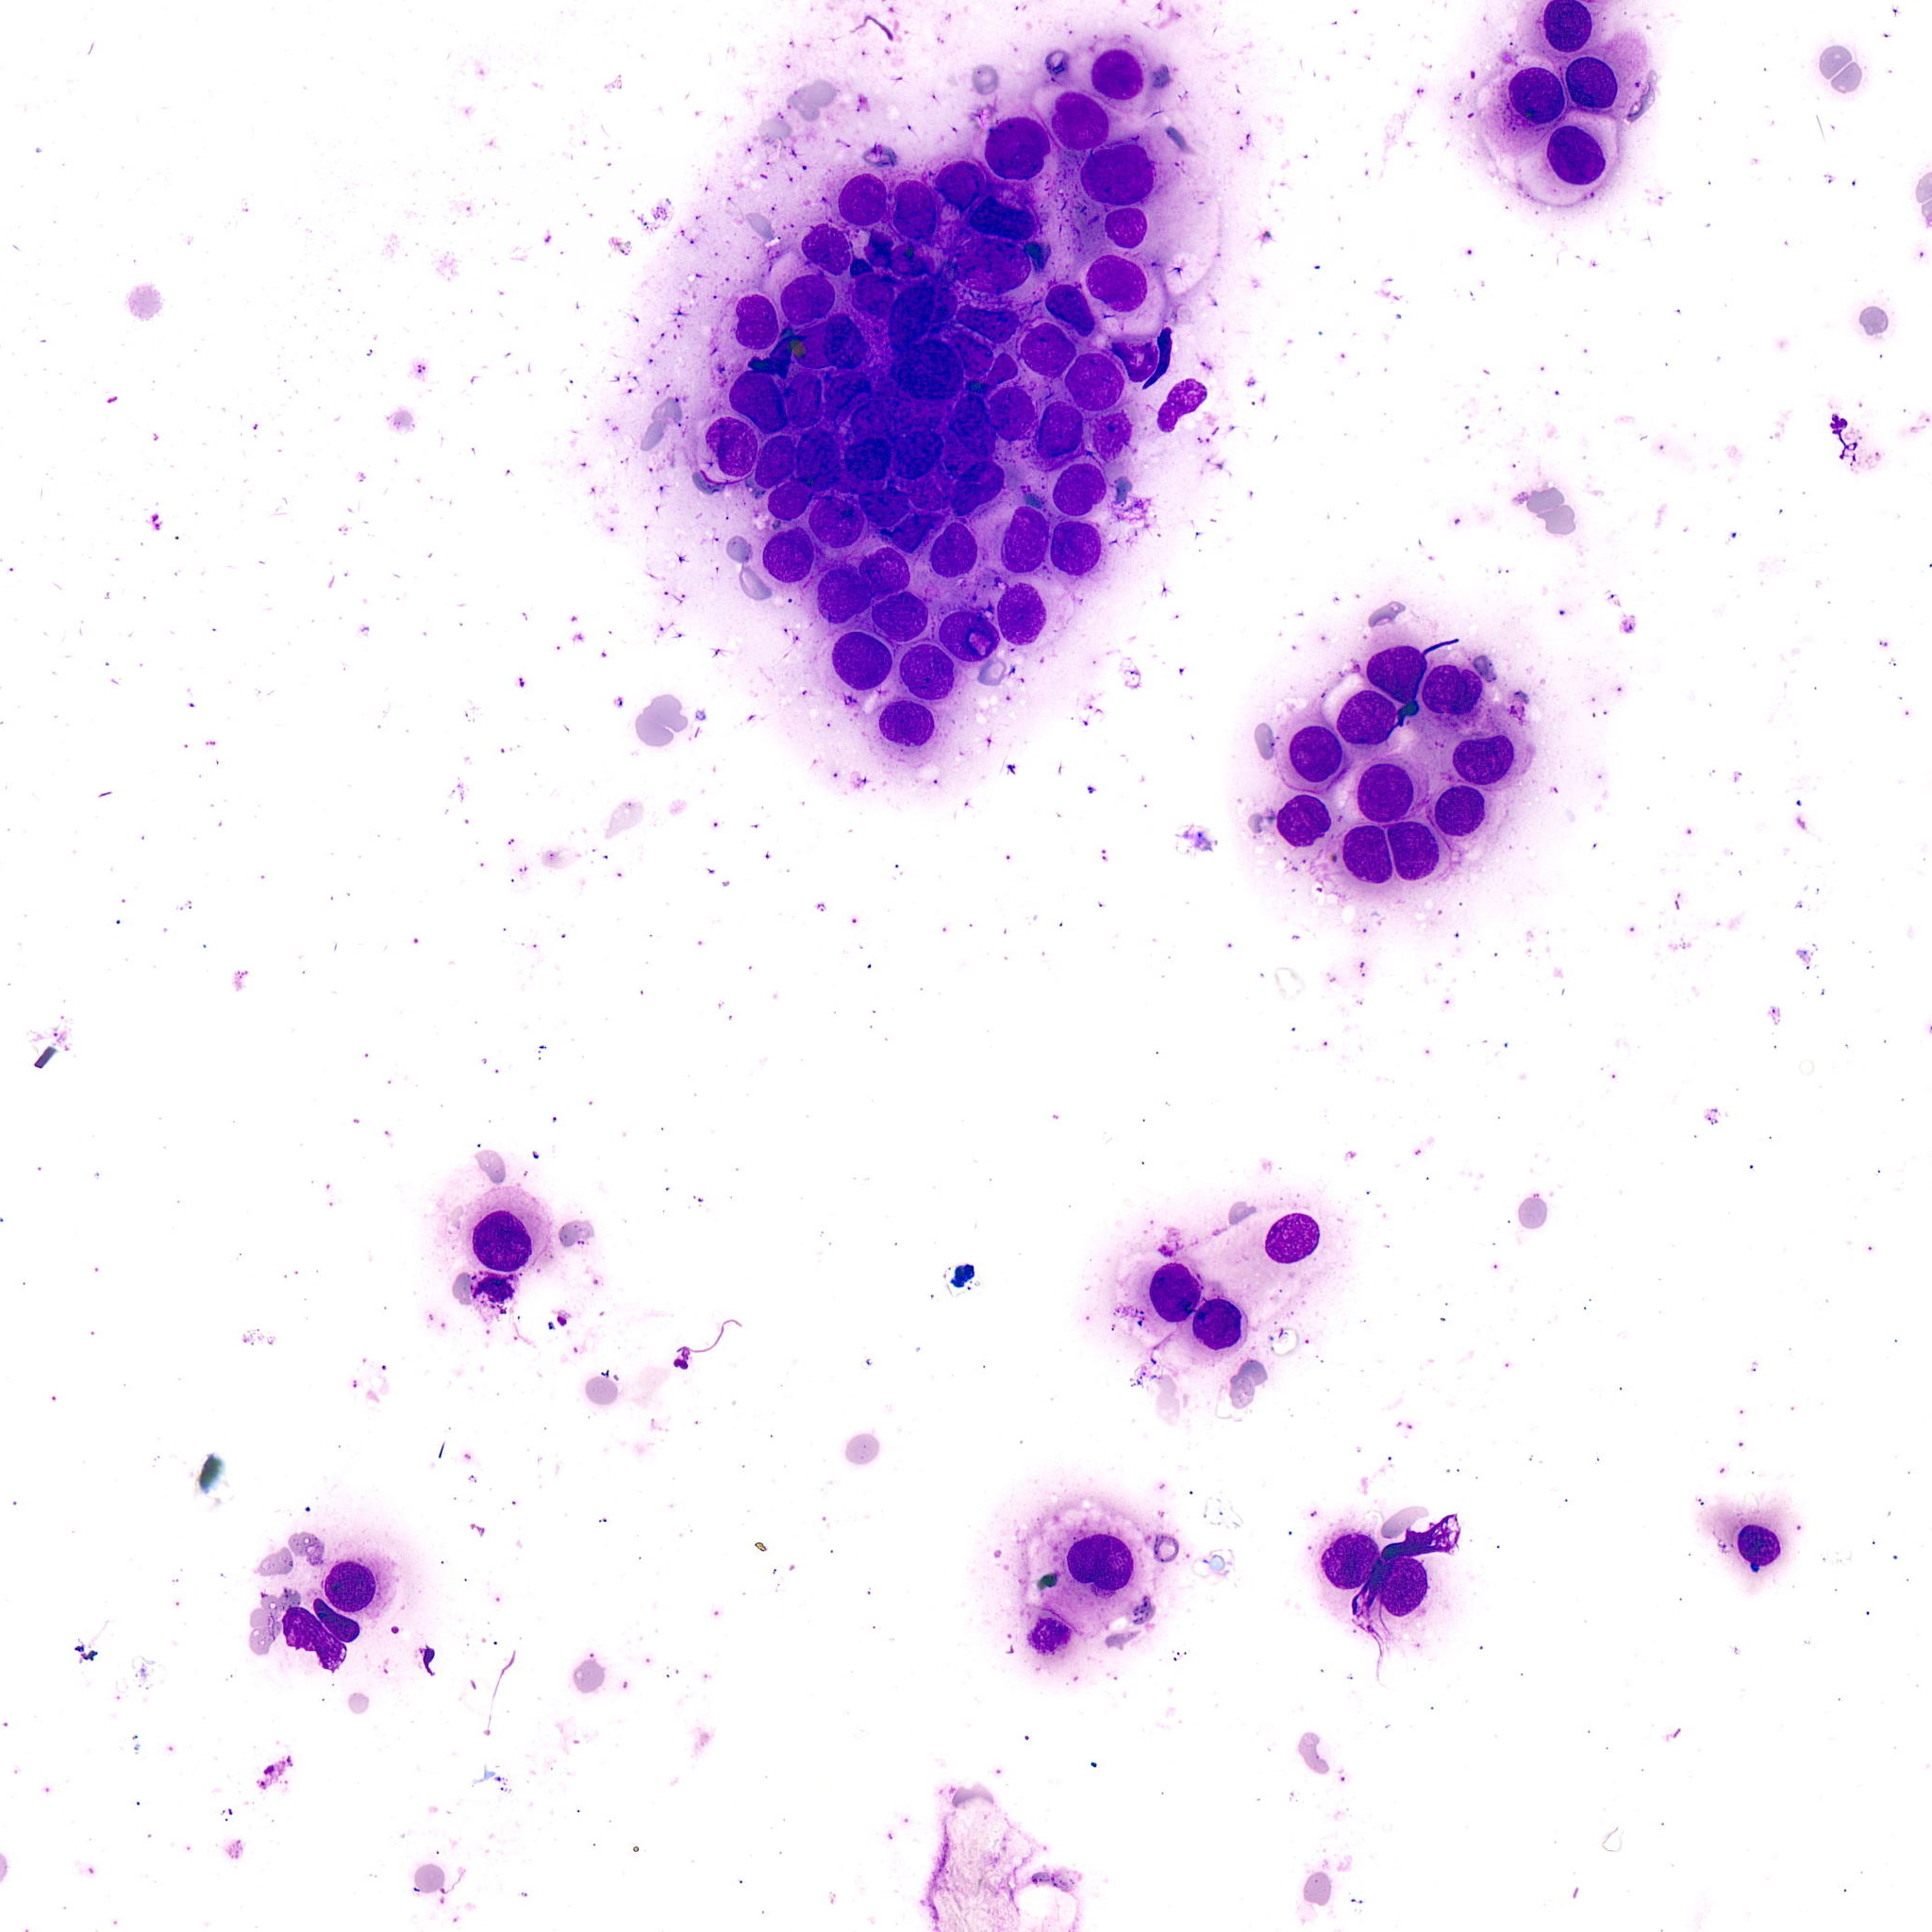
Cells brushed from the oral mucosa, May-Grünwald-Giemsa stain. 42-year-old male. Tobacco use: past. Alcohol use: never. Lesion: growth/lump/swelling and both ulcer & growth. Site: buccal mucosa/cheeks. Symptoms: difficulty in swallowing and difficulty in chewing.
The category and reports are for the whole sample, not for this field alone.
Sample category IV (scale I to IV): malignant cells with marked atypia.
Patient's initial cytology report: Cancer.
Review of this slide: SCC.
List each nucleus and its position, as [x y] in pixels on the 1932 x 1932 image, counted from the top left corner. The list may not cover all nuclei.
Nuclei: [1567 26]; [1117 74]; [1591 83]; [1536 96]; [1082 120]; [1017 149]; [1576 155]; [1119 173]; [956 185]; [862 200]; [916 209]; [1003 218]; [1125 228]; [827 249]; [993 266]; [1117 283]; [874 298]; [807 299]; [1070 310]; [757 321]; [846 341]; [1049 350]; [927 370]; [1096 382]; [760 401]; [803 402]; [1011 414]; [975 427]; [1059 431]; [1112 435]; [731 447]; [817 460]; [868 460]; [775 461]; [980 489]; [1078 489]; [836 522]; [1076 548]; [953 550]; [788 556]; [843 594]; [901 617]; [969 635]; [862 660]; [928 672]; [1396 675]; [1452 690]; [1367 717]; [907 723]; [1315 754]; [1483 760]; [1384 792]; [1459 810]; [1303 820]; [1413 850]; [1367 854]; [1292 1238]; [501 1241]; [1175 1292]; [1217 1324]; [1759 1545]; [1099 1563]; [350 1586]